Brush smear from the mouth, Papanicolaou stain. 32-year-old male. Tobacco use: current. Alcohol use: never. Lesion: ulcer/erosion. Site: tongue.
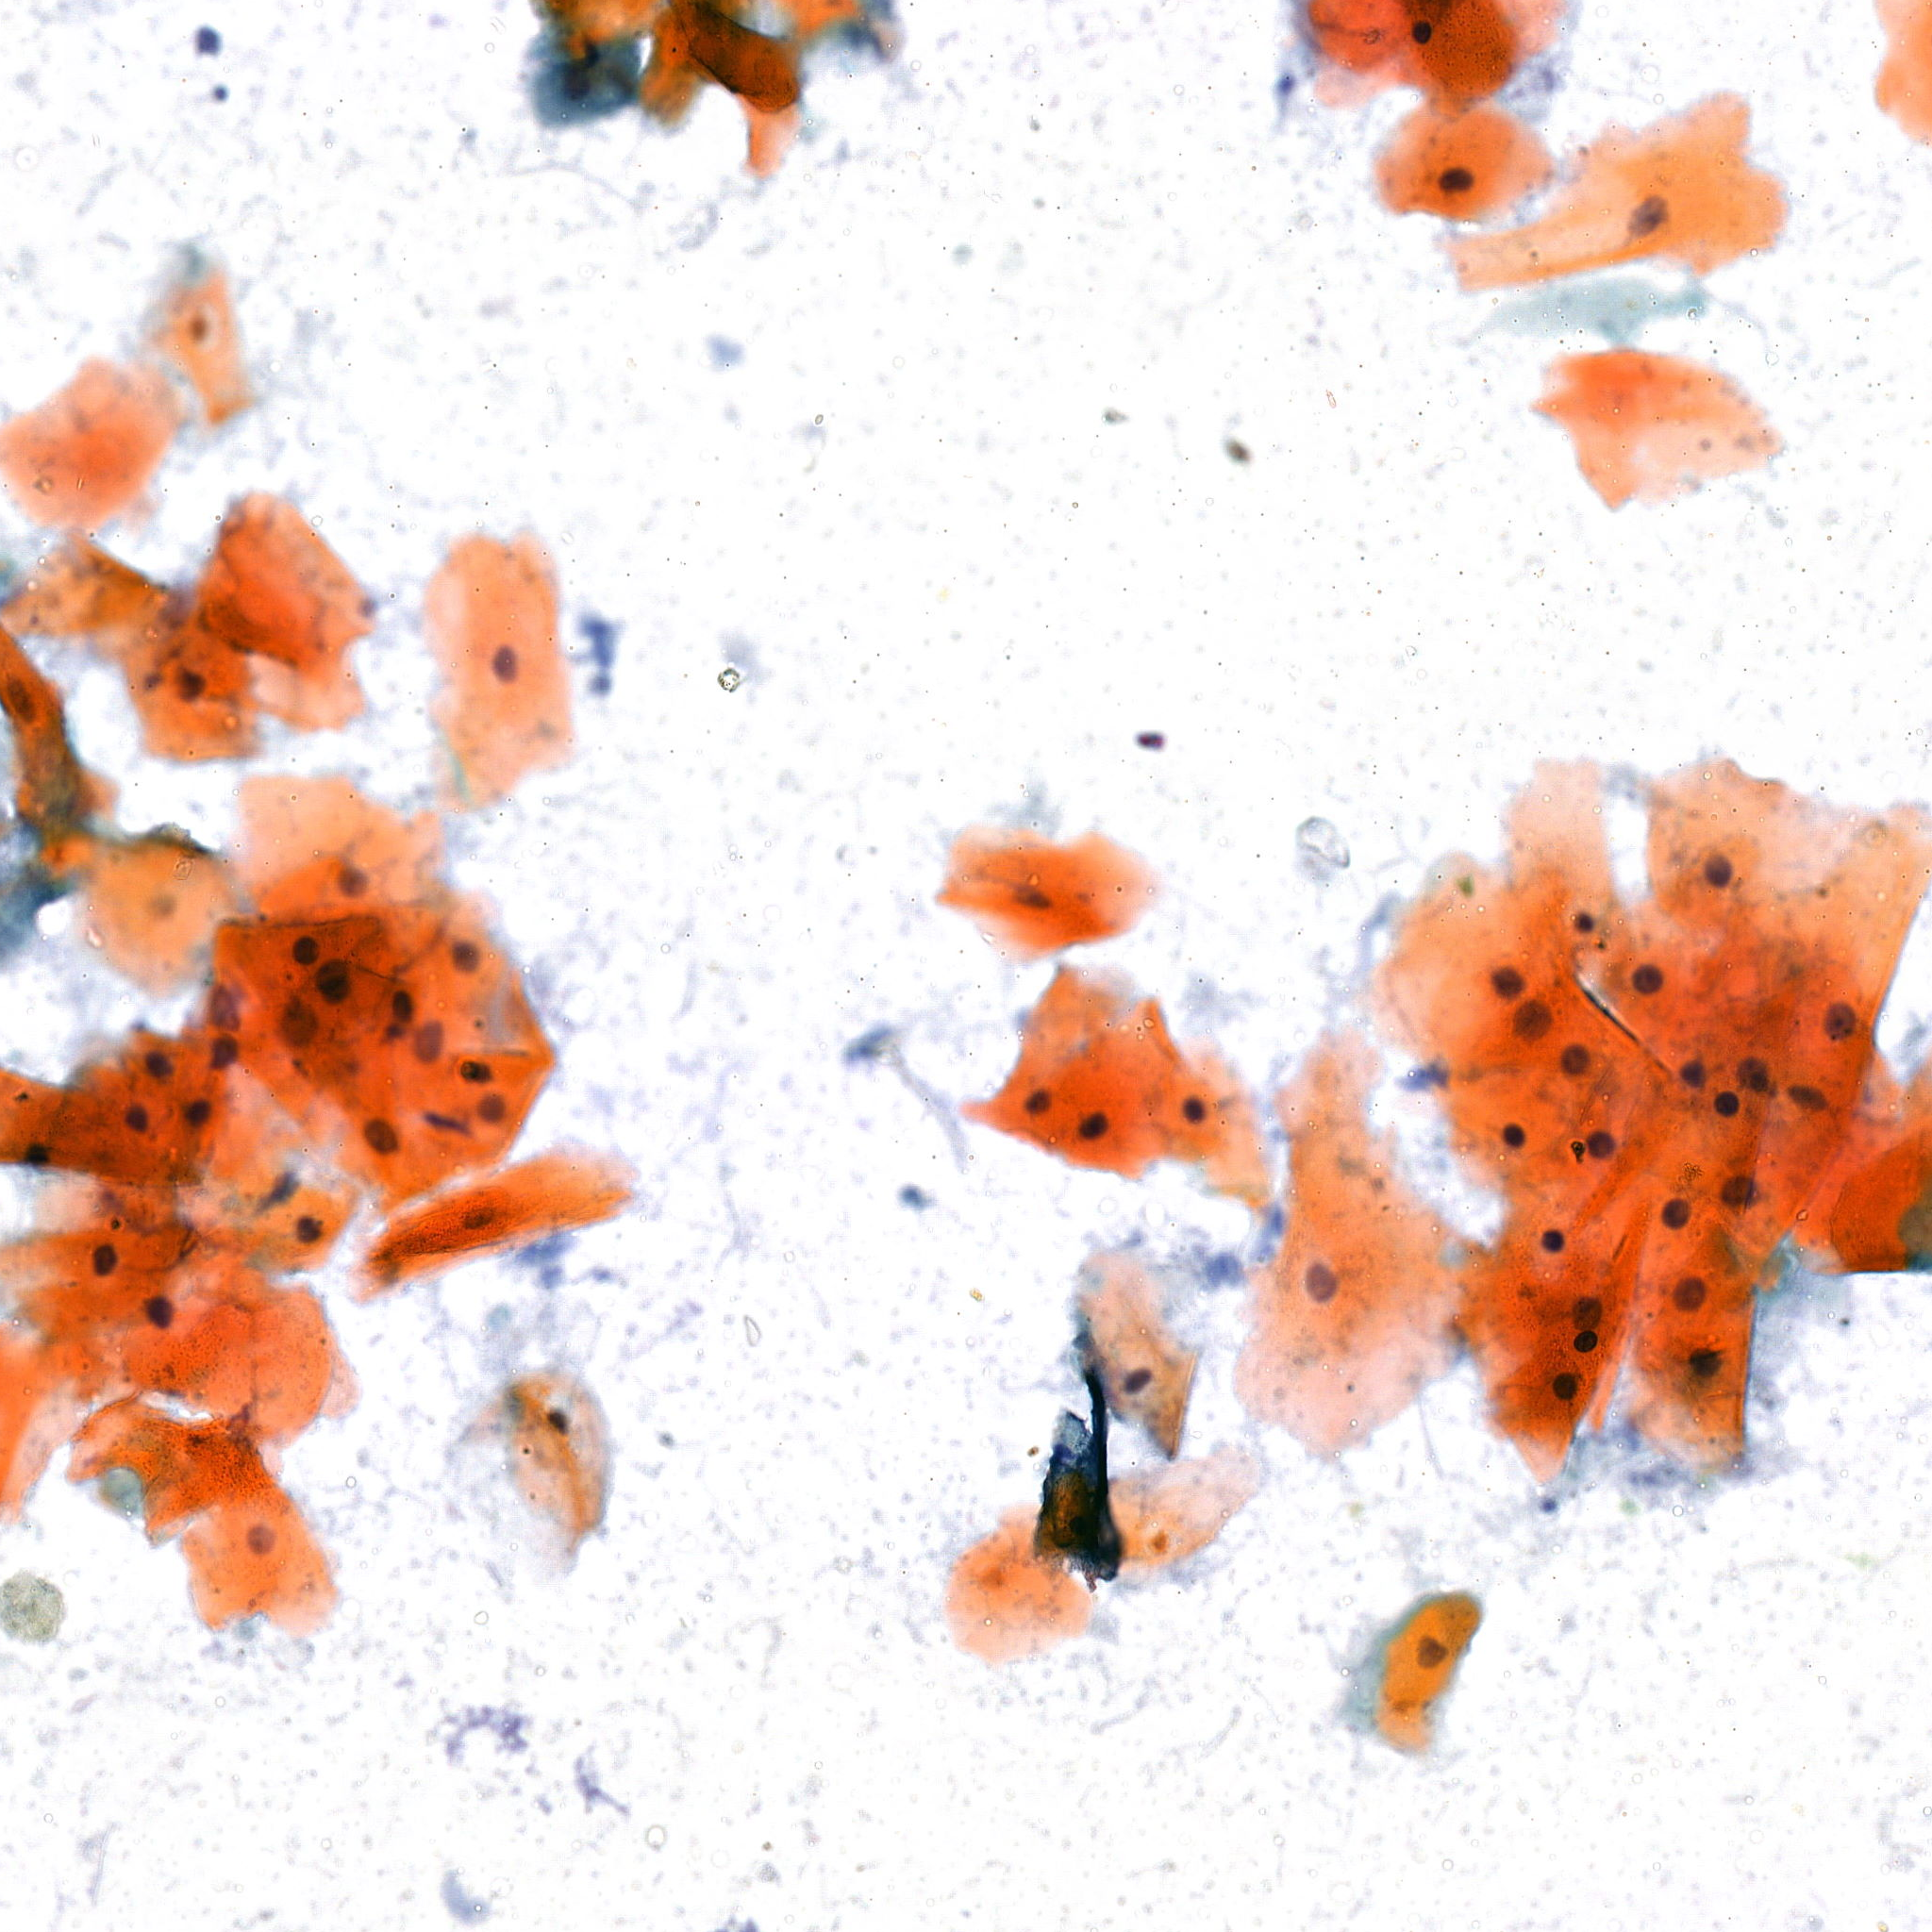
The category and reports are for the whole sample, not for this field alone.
Sample category I (scale I to IV): benign squamous cells without atypia.
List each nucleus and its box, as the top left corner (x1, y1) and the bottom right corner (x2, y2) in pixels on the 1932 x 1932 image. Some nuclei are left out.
Nuclei: x1=1414, y1=22, x2=1430, y2=43; x1=1438, y1=168, x2=1472, y2=195; x1=1630, y1=197, x2=1663, y2=236; x1=493, y1=642, x2=519, y2=685; x1=181, y1=672, x2=208, y2=703; x1=1706, y1=853, x2=1734, y2=890; x1=336, y1=867, x2=369, y2=900; x1=1016, y1=890, x2=1050, y2=907; x1=291, y1=934, x2=320, y2=966; x1=451, y1=939, x2=479, y2=974; x1=1632, y1=962, x2=1662, y2=994; x1=1494, y1=968, x2=1524, y2=998; x1=1515, y1=1001, x2=1553, y2=1041; x1=286, y1=996, x2=318, y2=1047; x1=1823, y1=1003, x2=1856, y2=1042; x1=416, y1=1023, x2=443, y2=1065; x1=213, y1=1036, x2=237, y2=1069; x1=1560, y1=1043, x2=1591, y2=1074; x1=147, y1=1052, x2=173, y2=1074; x1=1679, y1=1058, x2=1707, y2=1091; x1=1739, y1=1057, x2=1767, y2=1093; x1=1788, y1=1086, x2=1827, y2=1113; x1=1024, y1=1090, x2=1051, y2=1114; x1=1714, y1=1091, x2=1739, y2=1118; x1=478, y1=1093, x2=505, y2=1123; x1=1184, y1=1098, x2=1203, y2=1122; x1=185, y1=1099, x2=211, y2=1129; x1=125, y1=1106, x2=147, y2=1133; x1=1079, y1=1110, x2=1108, y2=1141; x1=1504, y1=1122, x2=1525, y2=1147; x1=364, y1=1120, x2=396, y2=1152; x1=1585, y1=1130, x2=1617, y2=1160; x1=1724, y1=1174, x2=1758, y2=1208; x1=1661, y1=1198, x2=1691, y2=1232; x1=296, y1=1216, x2=322, y2=1241; x1=1541, y1=1228, x2=1565, y2=1254; x1=95, y1=1245, x2=116, y2=1274; x1=1307, y1=1262, x2=1337, y2=1304; x1=1671, y1=1276, x2=1705, y2=1313; x1=1574, y1=1296, x2=1605, y2=1328; x1=146, y1=1296, x2=173, y2=1329; x1=1690, y1=1348, x2=1721, y2=1378; x1=1125, y1=1369, x2=1150, y2=1393; x1=1552, y1=1373, x2=1577, y2=1402; x1=246, y1=1524, x2=278, y2=1555; x1=1417, y1=1635, x2=1448, y2=1668
First report, for the patient: Normal.
Second report, for this slide: NILM.